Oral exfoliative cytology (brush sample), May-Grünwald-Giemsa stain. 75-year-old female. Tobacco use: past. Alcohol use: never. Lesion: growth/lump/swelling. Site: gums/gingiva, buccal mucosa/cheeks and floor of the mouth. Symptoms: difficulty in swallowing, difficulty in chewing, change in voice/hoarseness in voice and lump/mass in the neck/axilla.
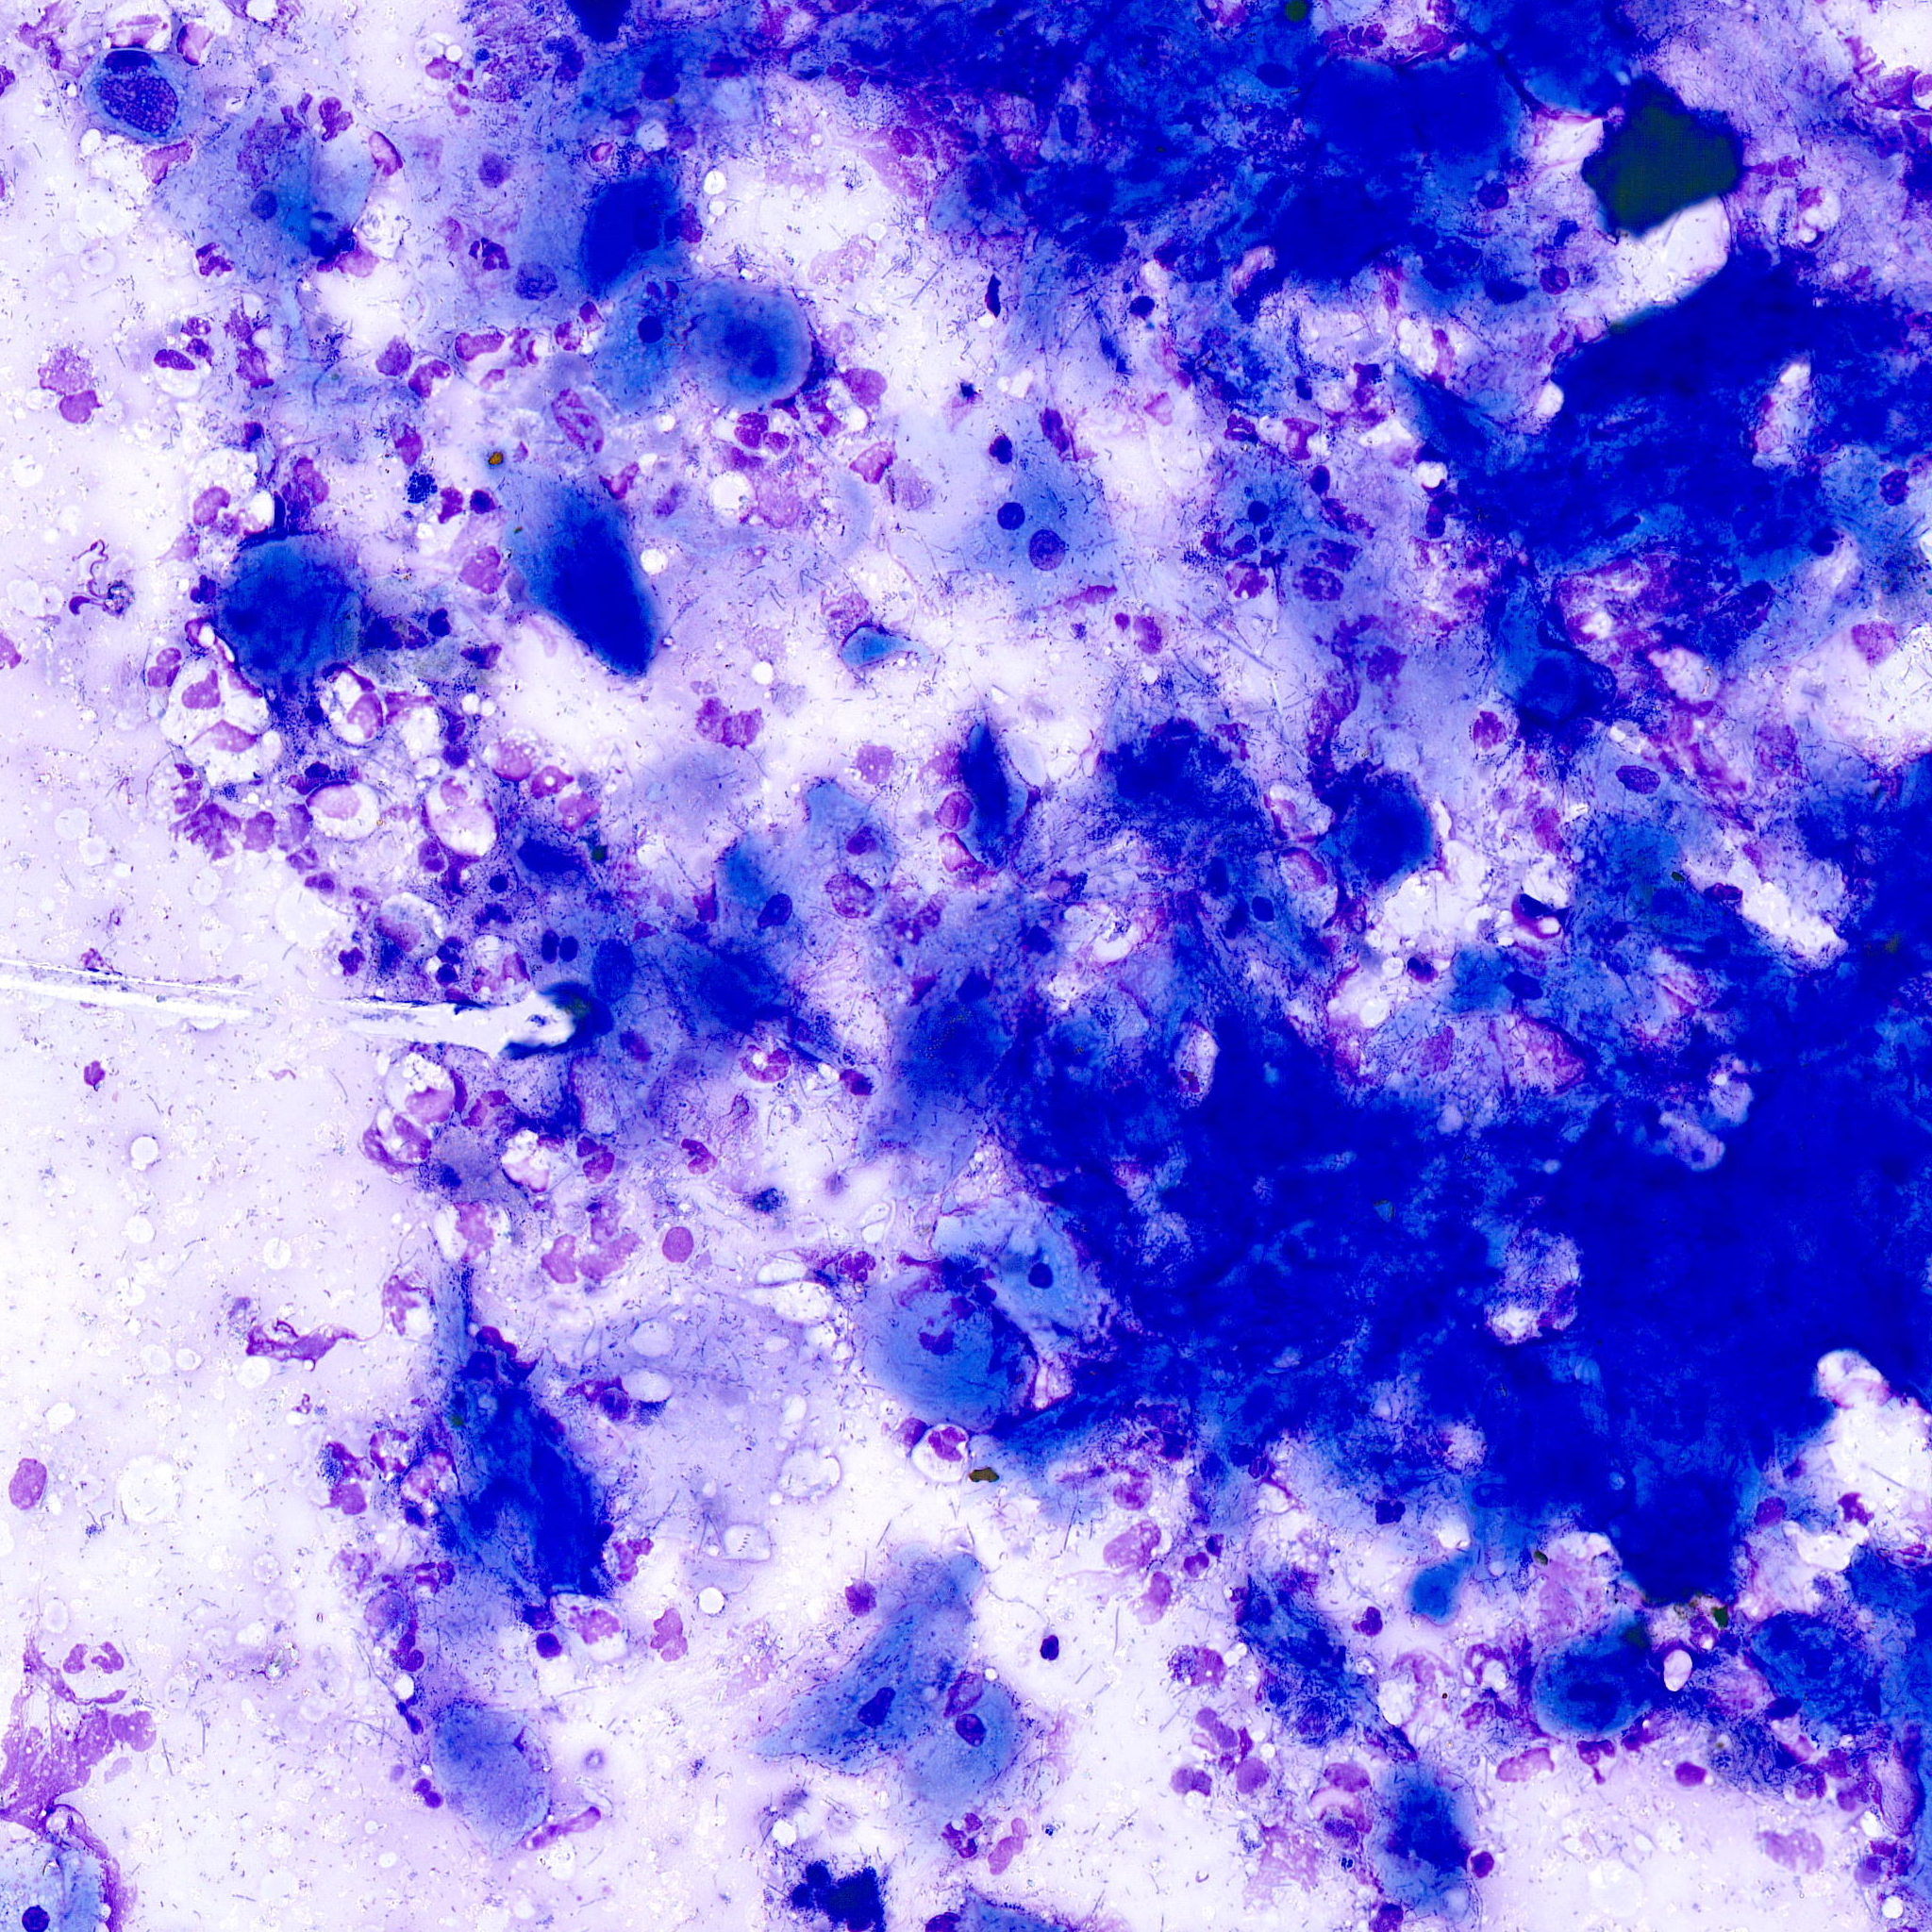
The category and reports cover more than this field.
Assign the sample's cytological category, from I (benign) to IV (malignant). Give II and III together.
Category IV: malignant cells with marked atypia.
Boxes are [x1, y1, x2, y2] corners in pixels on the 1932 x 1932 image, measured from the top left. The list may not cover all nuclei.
Nuclei: [1255, 60, 1297, 89]; [641, 53, 679, 100]; [1912, 72, 1931, 98]; [477, 154, 509, 188]; [1475, 178, 1508, 209]; [250, 189, 277, 219]; [515, 263, 558, 300]; [1487, 278, 1528, 304]; [636, 314, 664, 345]; [750, 354, 777, 377]; [1878, 469, 1908, 505]; [1246, 499, 1270, 525]; [996, 502, 1025, 530]; [1028, 528, 1067, 570]; [1296, 565, 1343, 601]; [1536, 619, 1570, 650]; [853, 742, 896, 786]; [1615, 765, 1660, 794]; [757, 892, 792, 928]; [1704, 936, 1732, 960]; [595, 941, 634, 1006]; [1503, 971, 1542, 1000]; [620, 1029, 652, 1062]; [1027, 1261, 1054, 1289]; [918, 1329, 955, 1355]; [534, 1445, 566, 1501]; [857, 1686, 894, 1727]; [957, 1713, 986, 1746]; [21, 1905, 50, 1931]
Patient's initial cytology report: Squamous cell carcinoma.
Review of this slide: SCC.